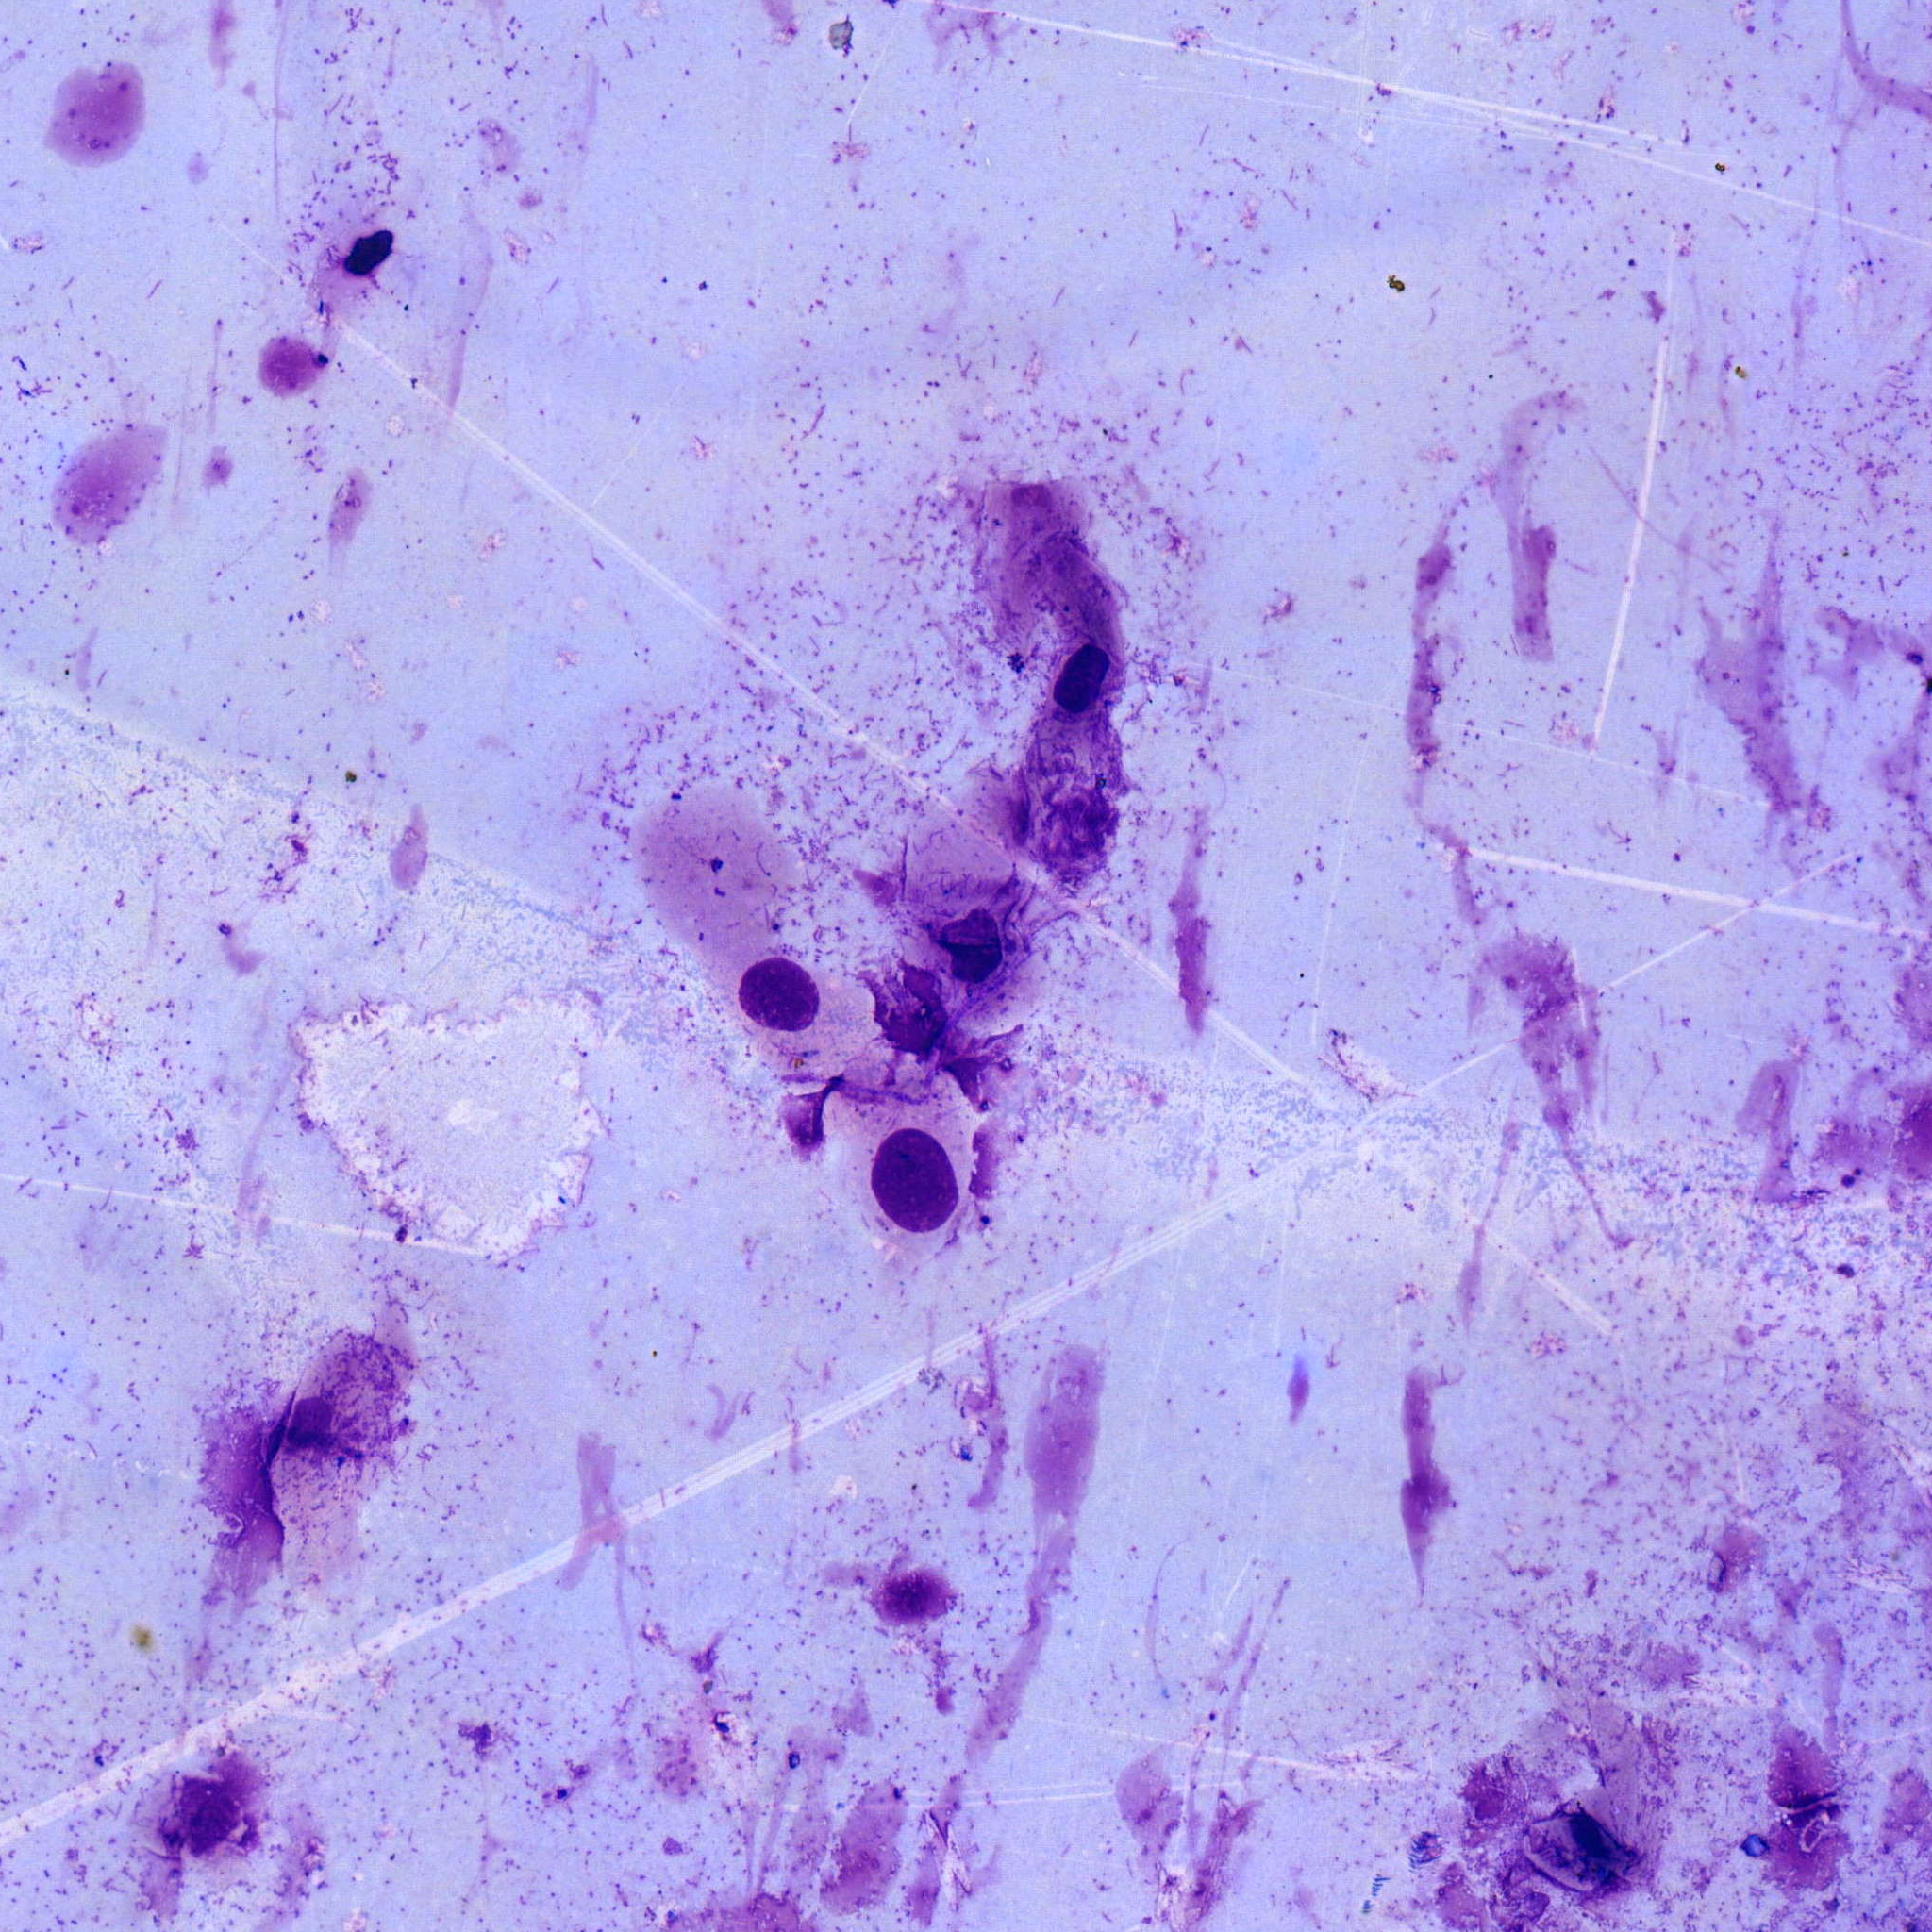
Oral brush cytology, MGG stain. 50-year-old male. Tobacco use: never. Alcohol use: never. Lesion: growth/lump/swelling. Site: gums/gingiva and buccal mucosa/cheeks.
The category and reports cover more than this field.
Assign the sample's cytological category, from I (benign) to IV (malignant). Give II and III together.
Category IV: malignant cells.
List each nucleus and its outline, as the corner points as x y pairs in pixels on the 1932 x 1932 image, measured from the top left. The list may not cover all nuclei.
- [1054 689 1054 697 1057 703 1065 710 1073 714 1078 714 1089 709 1093 704 1099 692 1101 681 1108 670 1108 656 1106 650 1099 646 1087 644 1074 652 1066 671 1058 679]: nucleus
- [943 933 943 941 953 956 952 970 956 977 966 981 976 981 991 974 997 968 1000 962 1000 949 995 940 995 930 987 913 977 910 972 913 968 920 956 920 948 924]: nucleus
- [738 991 739 1003 745 1013 756 1023 768 1027 791 1031 805 1028 811 1023 818 1008 818 991 814 982 799 965 785 958 769 958 748 967 742 974]: nucleus
- [871 1169 871 1189 876 1201 887 1217 903 1228 920 1231 935 1228 947 1218 956 1204 958 1196 956 1180 945 1152 933 1137 923 1130 900 1128 891 1132 881 1141 876 1148]: nucleus
- [287 1430 289 1443 297 1446 311 1444 326 1428 332 1417 331 1406 322 1398 308 1398 298 1402]: nucleus
Original report on the patient: Squamous cell carcinoma.
Later read of this slide: Atypical cells; SCC.